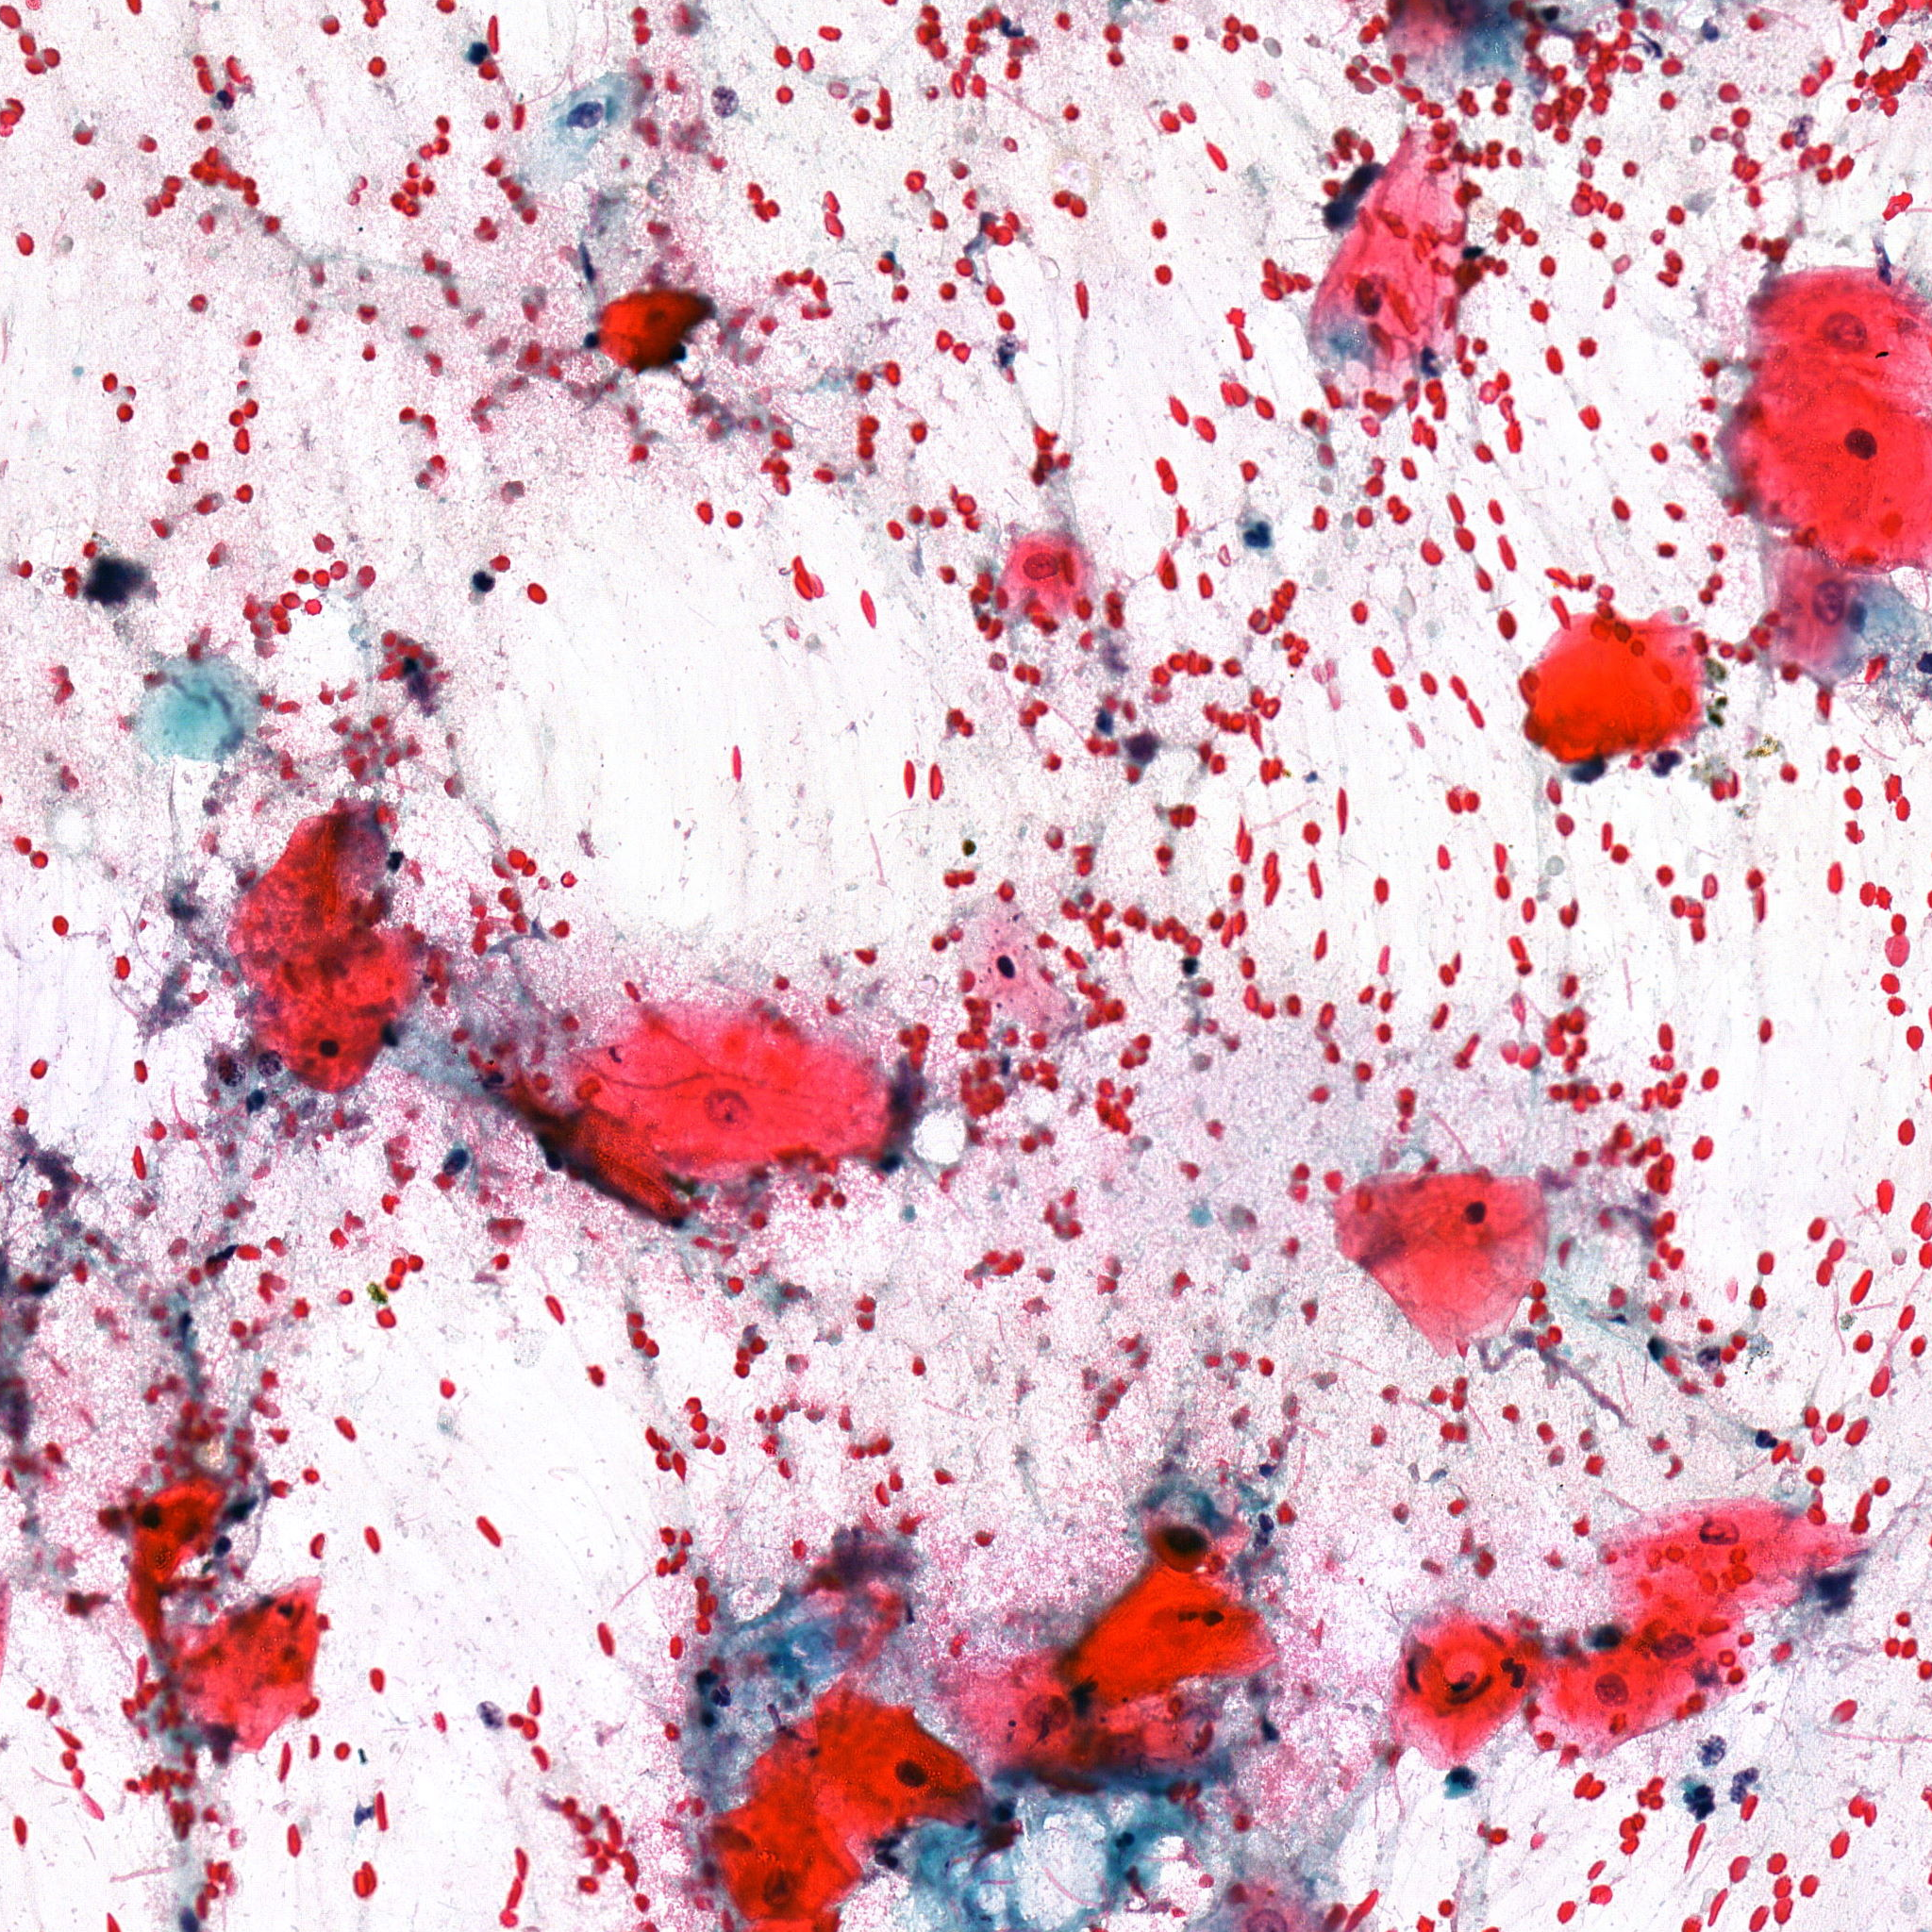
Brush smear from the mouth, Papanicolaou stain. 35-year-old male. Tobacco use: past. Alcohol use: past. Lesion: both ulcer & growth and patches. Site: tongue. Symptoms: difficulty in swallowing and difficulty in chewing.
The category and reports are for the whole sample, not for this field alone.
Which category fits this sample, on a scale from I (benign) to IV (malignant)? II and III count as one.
Category IV: malignant cells with marked atypia.
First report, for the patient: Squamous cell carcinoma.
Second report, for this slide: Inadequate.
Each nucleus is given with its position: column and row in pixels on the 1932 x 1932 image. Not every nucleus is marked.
Nuclei: column 1368, row 293; column 653, row 318; column 1844, row 332; column 1860, row 444; column 1041, row 566; column 1828, row 603; column 730, row 1111; column 1474, row 1213; column 1719, row 1532; column 1611, row 1689; column 1047, row 1715; column 911, row 1774; column 729, row 1837; column 781, row 1887